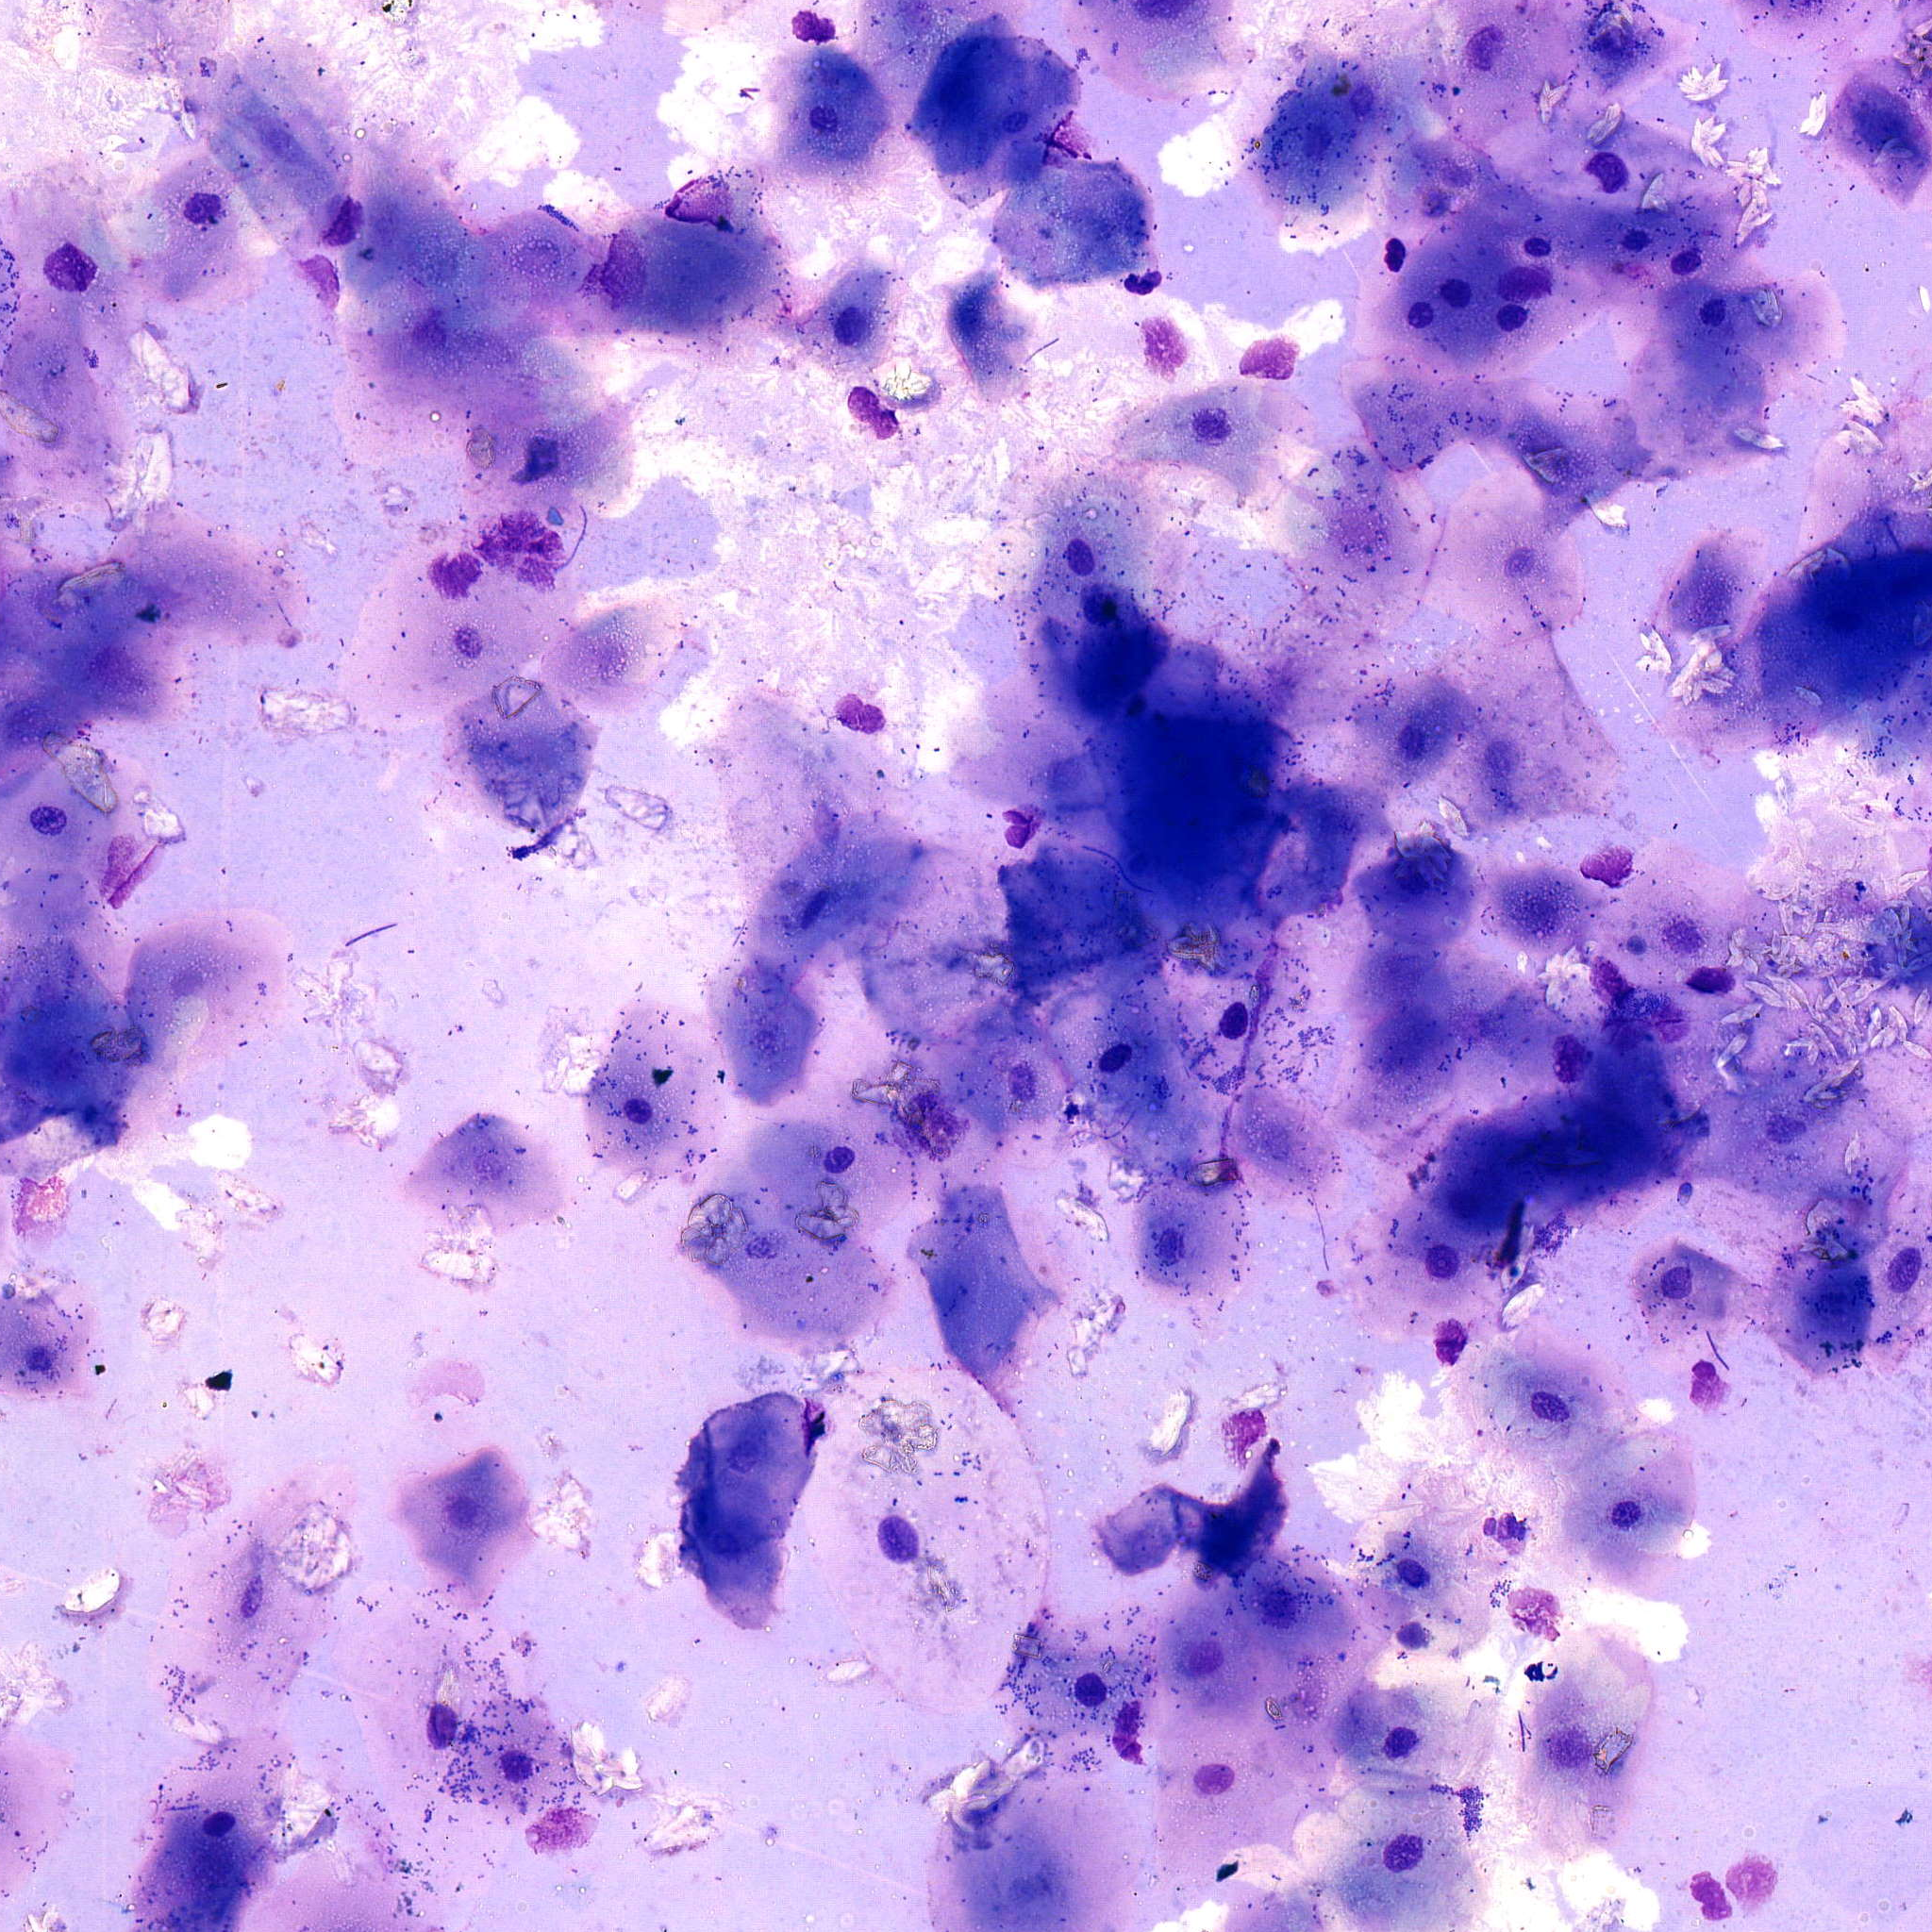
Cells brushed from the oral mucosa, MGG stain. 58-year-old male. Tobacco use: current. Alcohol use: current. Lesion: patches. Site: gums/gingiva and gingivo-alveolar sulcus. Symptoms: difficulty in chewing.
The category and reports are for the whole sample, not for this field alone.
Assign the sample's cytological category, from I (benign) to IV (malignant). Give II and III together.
Category II or III: mild changes up to atypical or suspicious cells, not definitely malignant.
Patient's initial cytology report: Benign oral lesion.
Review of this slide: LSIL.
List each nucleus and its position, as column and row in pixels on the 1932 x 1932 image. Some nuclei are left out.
Nuclei: column 824, row 120; column 1016, row 123; column 1607, row 171; column 204, row 208; column 1638, row 241; column 1685, row 261; column 70, row 266; column 1455, row 293; column 1713, row 311; column 1421, row 315; column 1512, row 317; column 851, row 325; column 1521, row 562; column 1099, row 611; column 48, row 820; column 1234, row 1020; column 1115, row 1058; column 637, row 1111; column 839, row 1159; column 1171, row 1247; column 1442, row 1261; column 1904, row 1272; column 1677, row 1283; column 462, row 1514; column 898, row 1539; column 1412, row 1573; column 1280, row 1610; column 1413, row 1635; column 1204, row 1658; column 1091, row 1690; column 443, row 1725; column 1401, row 1743; column 517, row 1766; column 1214, row 1779; column 219, row 1824; column 1404, row 1852